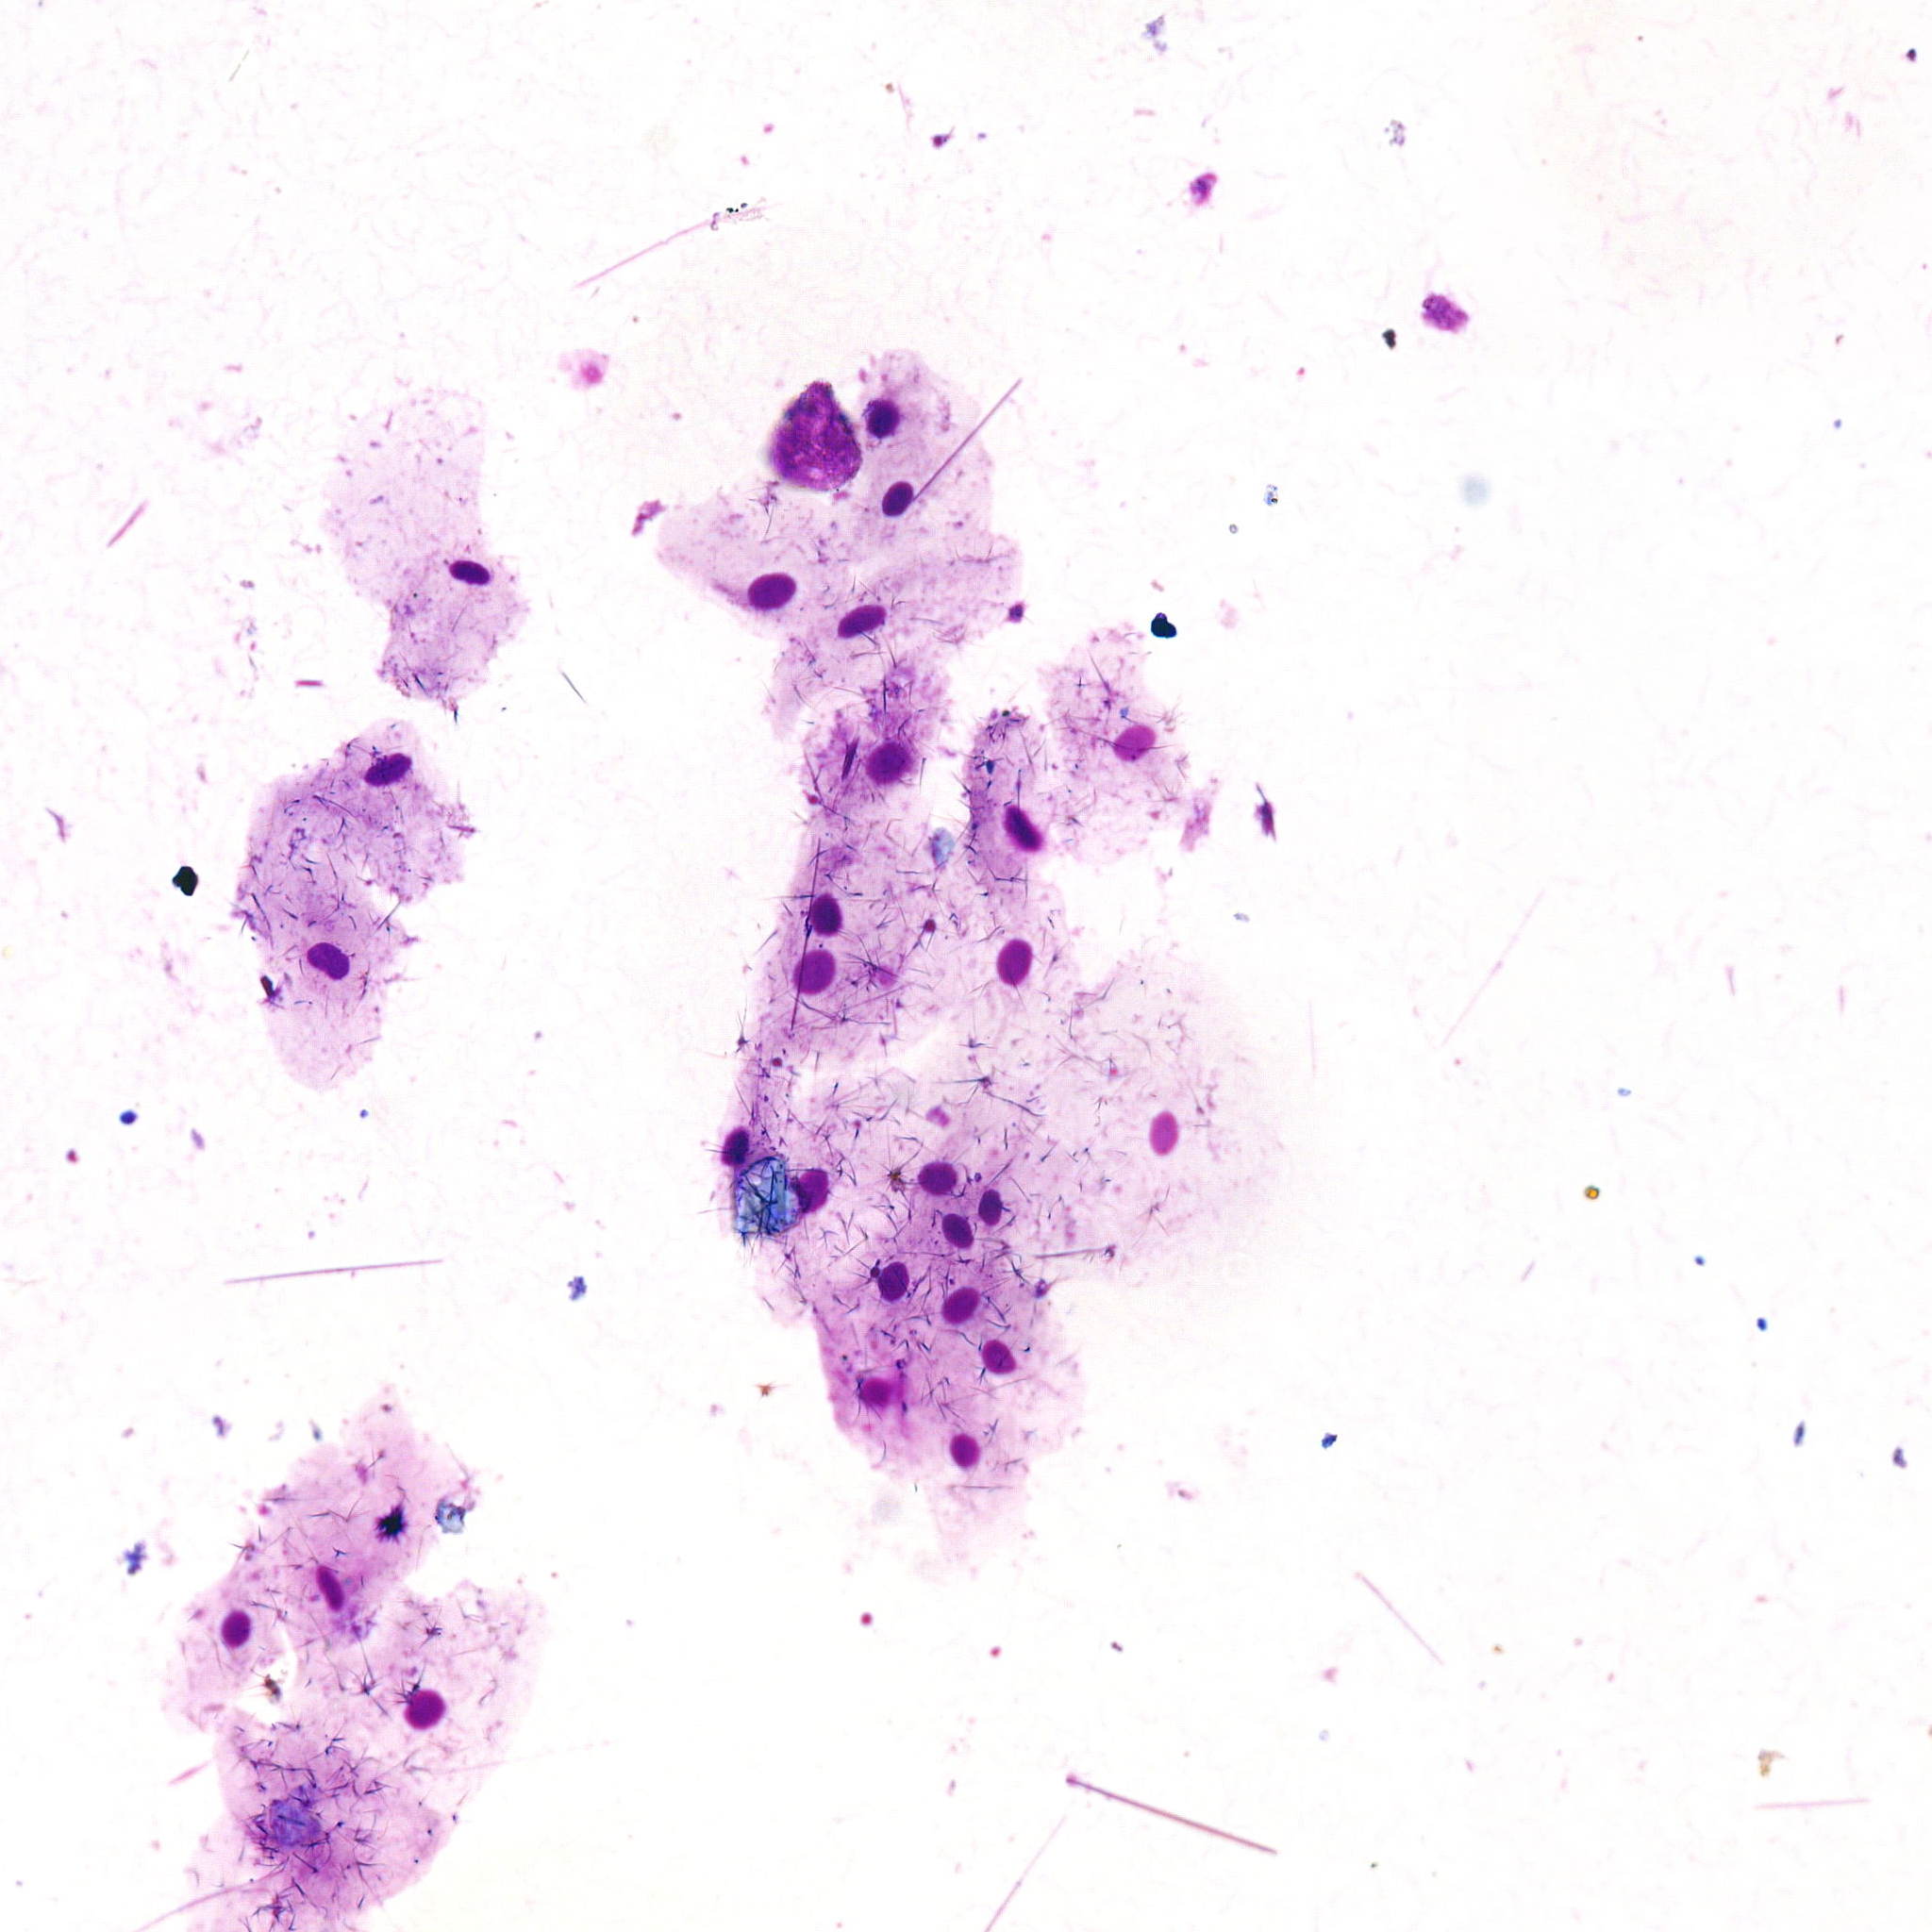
Cells brushed from the oral mucosa, MGG stain.
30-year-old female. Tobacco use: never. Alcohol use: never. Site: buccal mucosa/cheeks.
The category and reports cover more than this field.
Sample category I (scale I to IV): benign squamous cells without atypia.
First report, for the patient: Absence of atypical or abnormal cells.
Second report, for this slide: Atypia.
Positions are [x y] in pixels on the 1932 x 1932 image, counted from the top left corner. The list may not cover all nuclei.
Nuclei: [881 421]; [898 501]; [469 573]; [771 592]; [863 623]; [1135 743]; [886 764]; [387 770]; [1023 828]; [825 915]; [328 961]; [1014 963]; [815 972]; [1164 1134]; [736 1149]; [938 1180]; [814 1191]; [991 1208]; [958 1232]; [895 1282]; [960 1308]; [998 1357]; [883 1391]; [966 1451]; [330 1590]; [236 1628]; [425 1710]